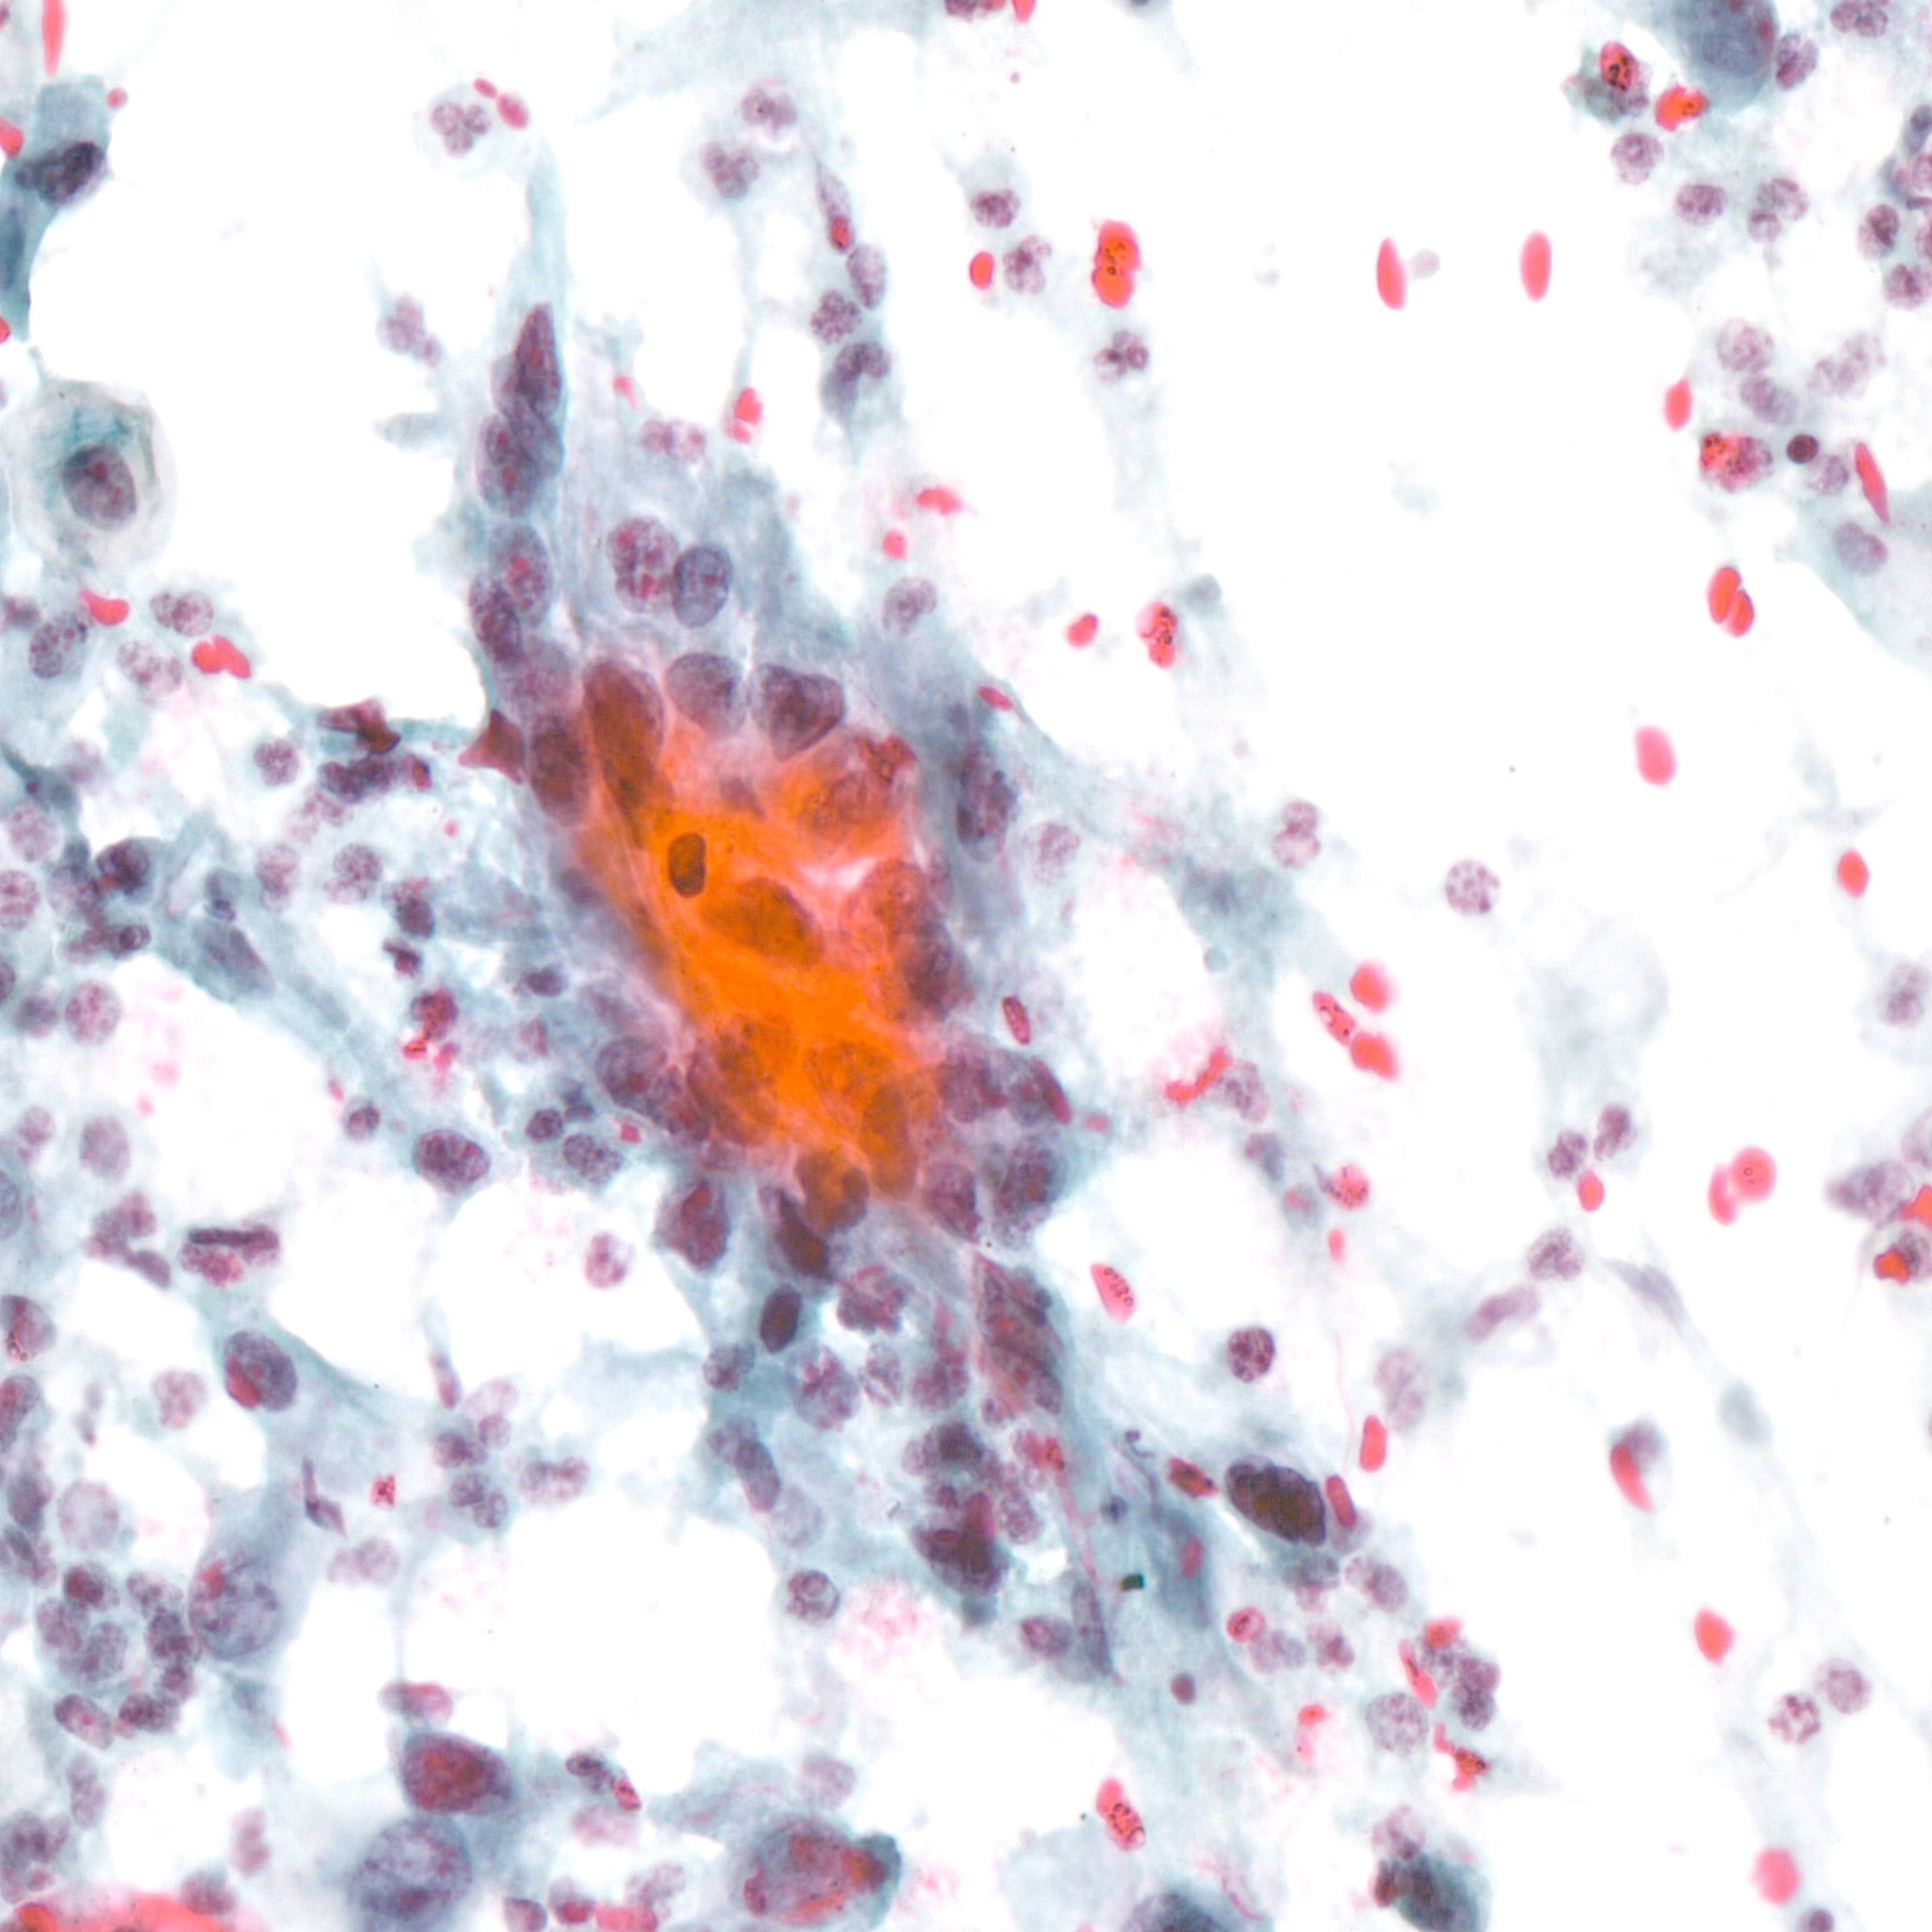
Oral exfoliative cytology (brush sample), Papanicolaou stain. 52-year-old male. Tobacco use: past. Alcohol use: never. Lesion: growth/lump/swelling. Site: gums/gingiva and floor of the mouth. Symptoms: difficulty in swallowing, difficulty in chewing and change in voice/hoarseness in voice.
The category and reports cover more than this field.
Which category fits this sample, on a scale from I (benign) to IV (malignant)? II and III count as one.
Category IV: malignant cells.
Original report on the patient: Squamous cell carcinoma.
Later read of this slide: Cell scant, binucleation, crumpled chromatin visible; SCC.
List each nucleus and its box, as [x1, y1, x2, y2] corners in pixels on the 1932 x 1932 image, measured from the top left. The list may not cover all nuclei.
Nuclei: [515, 302, 558, 412]; [490, 358, 565, 475]; [476, 417, 546, 516]; [63, 446, 132, 529]; [608, 519, 675, 613]; [499, 525, 549, 625]; [674, 544, 730, 628]; [469, 575, 525, 677]; [667, 653, 744, 737]; [745, 663, 845, 758]; [586, 662, 658, 792]; [526, 718, 586, 824]; [959, 743, 1008, 857]; [668, 835, 705, 894]; [839, 856, 931, 955]; [724, 876, 824, 971]; [600, 1040, 709, 1141]; [655, 1176, 724, 1272]; [974, 1251, 1061, 1362]; [981, 1341, 1064, 1416]; [1225, 1458, 1324, 1547]